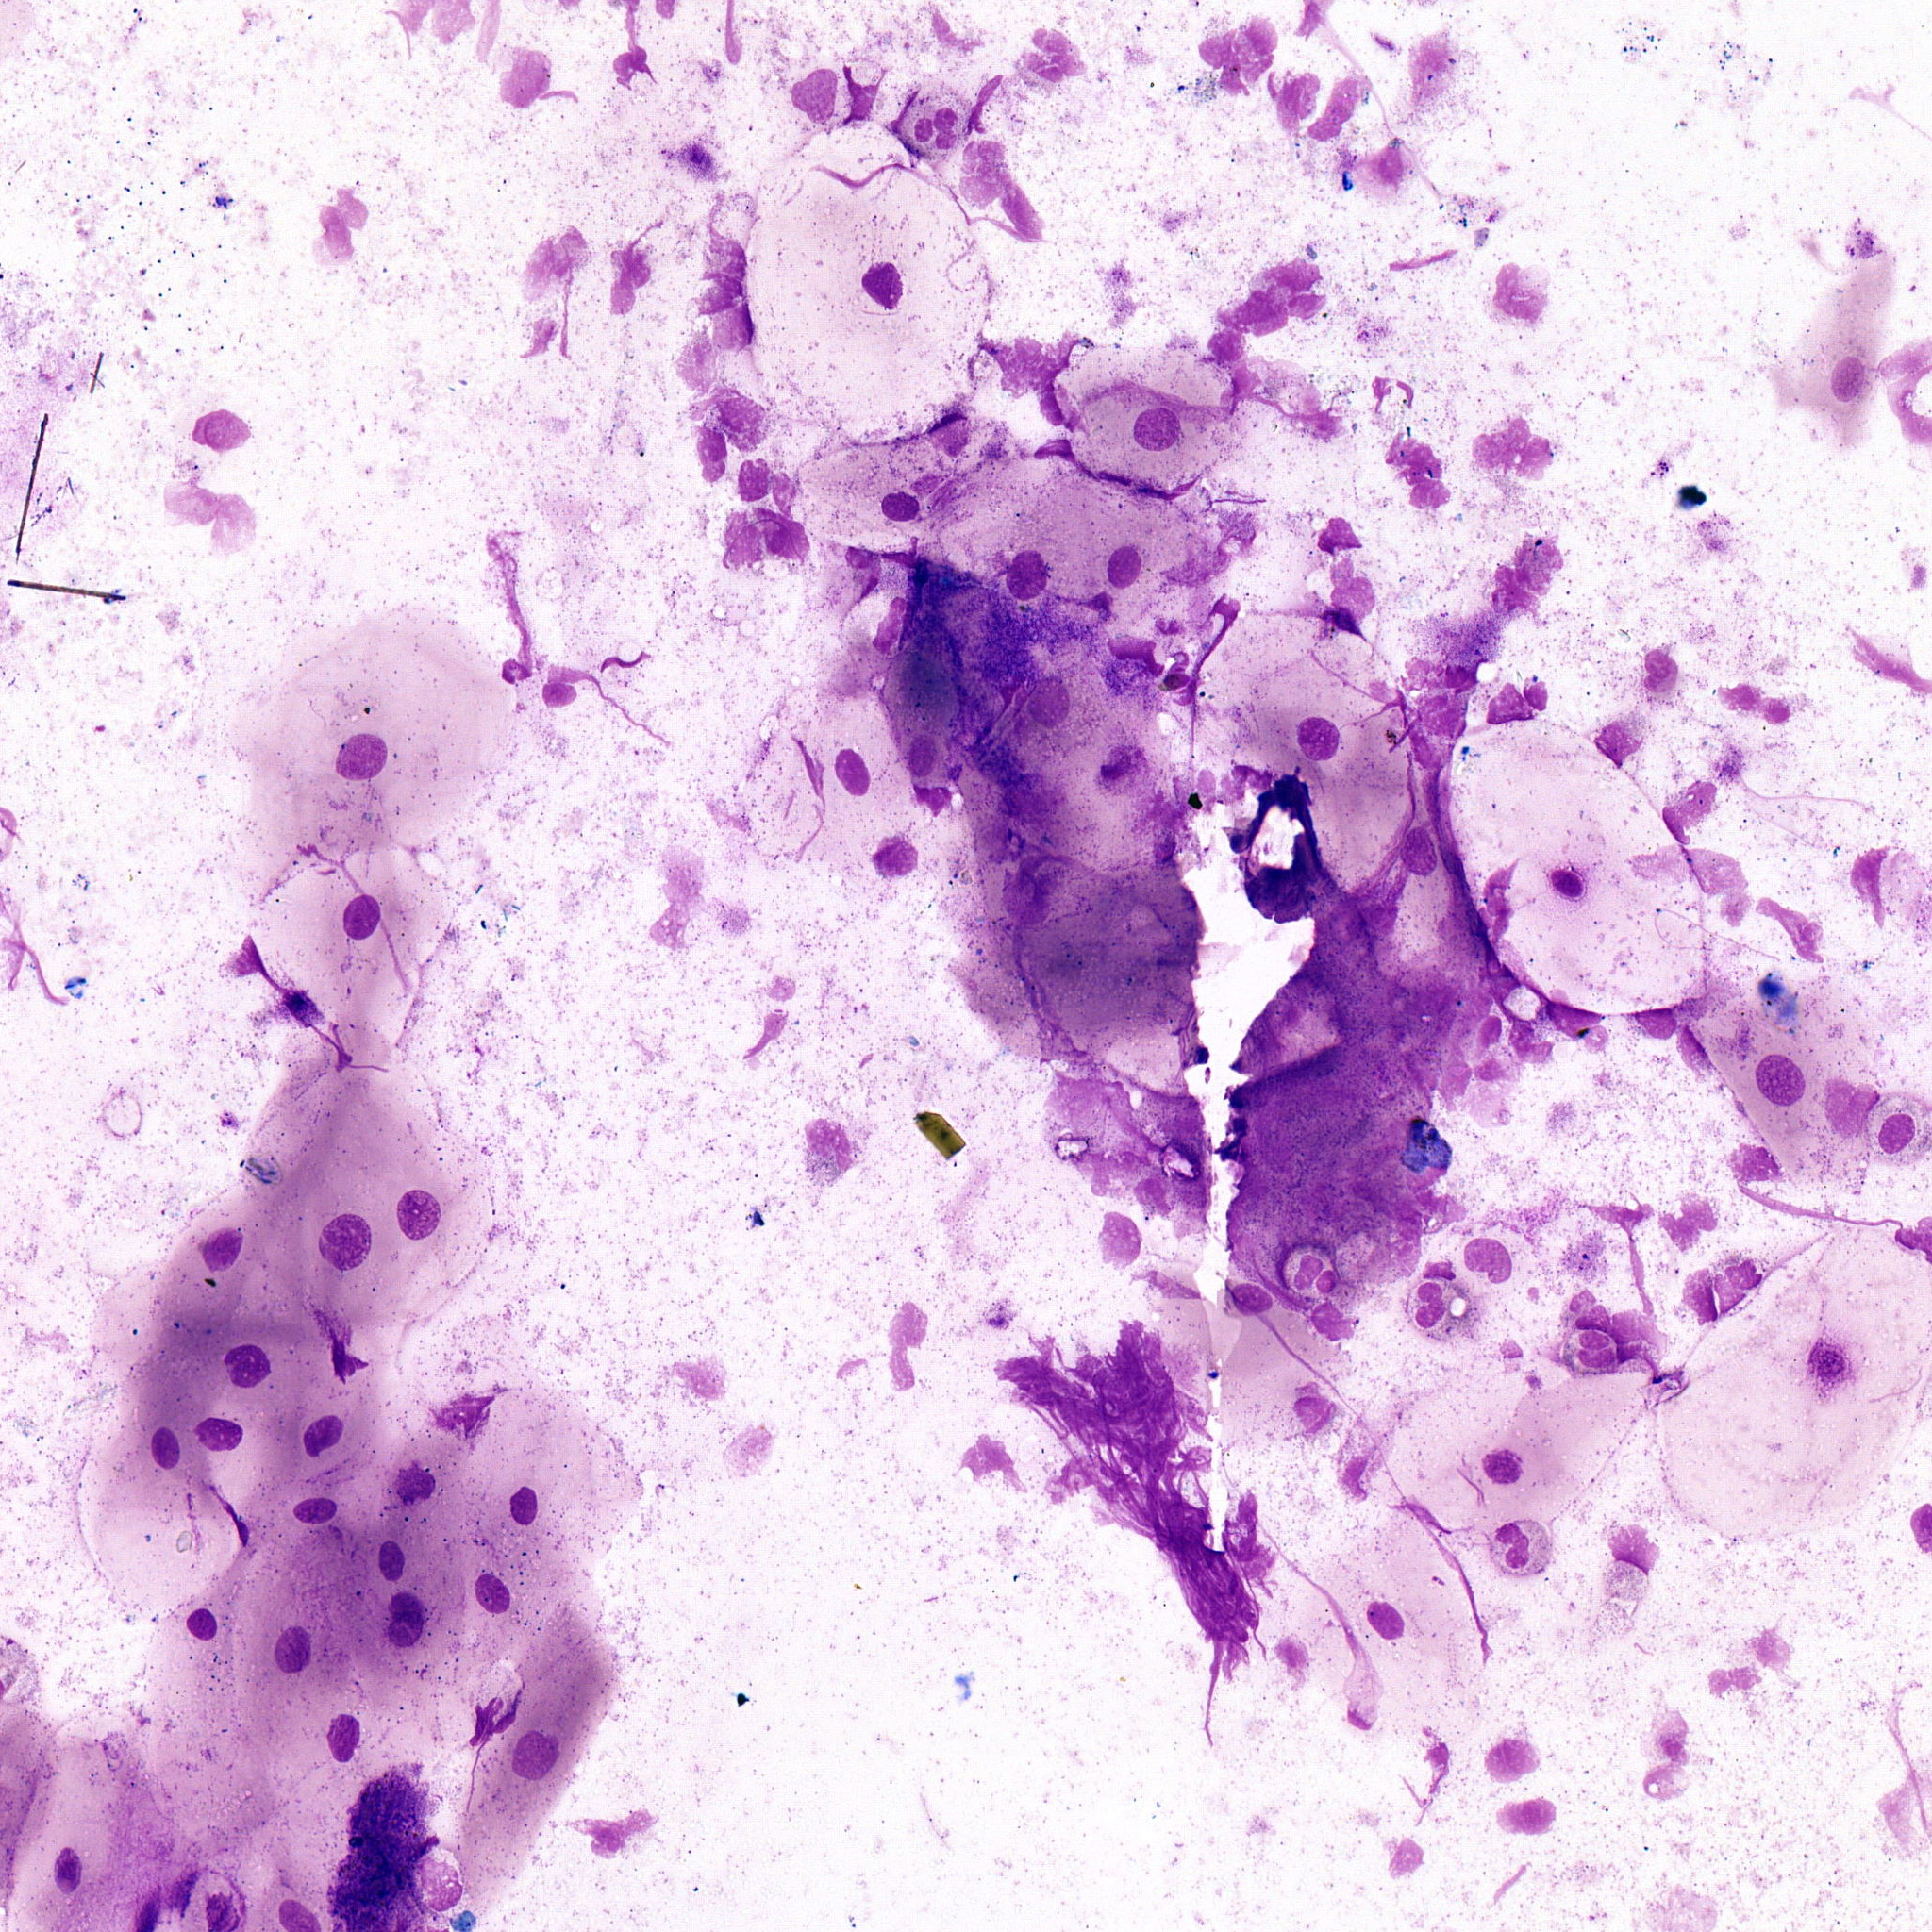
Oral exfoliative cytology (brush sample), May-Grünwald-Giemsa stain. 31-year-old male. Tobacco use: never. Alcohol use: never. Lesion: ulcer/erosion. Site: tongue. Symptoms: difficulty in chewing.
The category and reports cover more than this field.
The sample was graded category II or III on a scale from I to IV: mild changes up to atypical or suspicious cells, not definitely malignant.
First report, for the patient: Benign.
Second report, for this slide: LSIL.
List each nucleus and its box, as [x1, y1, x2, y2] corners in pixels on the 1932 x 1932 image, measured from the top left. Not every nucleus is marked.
Nuclei: [861, 261, 902, 308]; [1829, 356, 1870, 403]; [1132, 406, 1180, 451]; [881, 491, 921, 522]; [1107, 544, 1142, 588]; [1005, 551, 1050, 602]; [1027, 676, 1069, 727]; [1297, 716, 1339, 760]; [335, 733, 387, 779]; [834, 748, 870, 796]; [1400, 827, 1436, 875]; [1549, 867, 1584, 899]; [342, 893, 380, 940]; [1755, 1054, 1806, 1107]; [1877, 1113, 1914, 1153]; [396, 1189, 441, 1240]; [319, 1213, 372, 1271]; [199, 1226, 242, 1273]; [1807, 1338, 1851, 1391]; [224, 1344, 271, 1388]; [194, 1416, 242, 1452]; [302, 1415, 343, 1457]; [150, 1426, 180, 1468]; [1482, 1448, 1522, 1484]; [508, 1486, 538, 1525]; [292, 1496, 337, 1524]; [378, 1541, 405, 1580]; [474, 1571, 510, 1614]; [1366, 1600, 1404, 1640]; [186, 1607, 218, 1641]; [391, 1613, 423, 1646]; [274, 1626, 310, 1674]; [325, 1713, 360, 1762]; [510, 1731, 559, 1780]; [54, 1847, 82, 1892]; [132, 1891, 161, 1931]; [208, 1895, 238, 1932]; [278, 1898, 321, 1931]